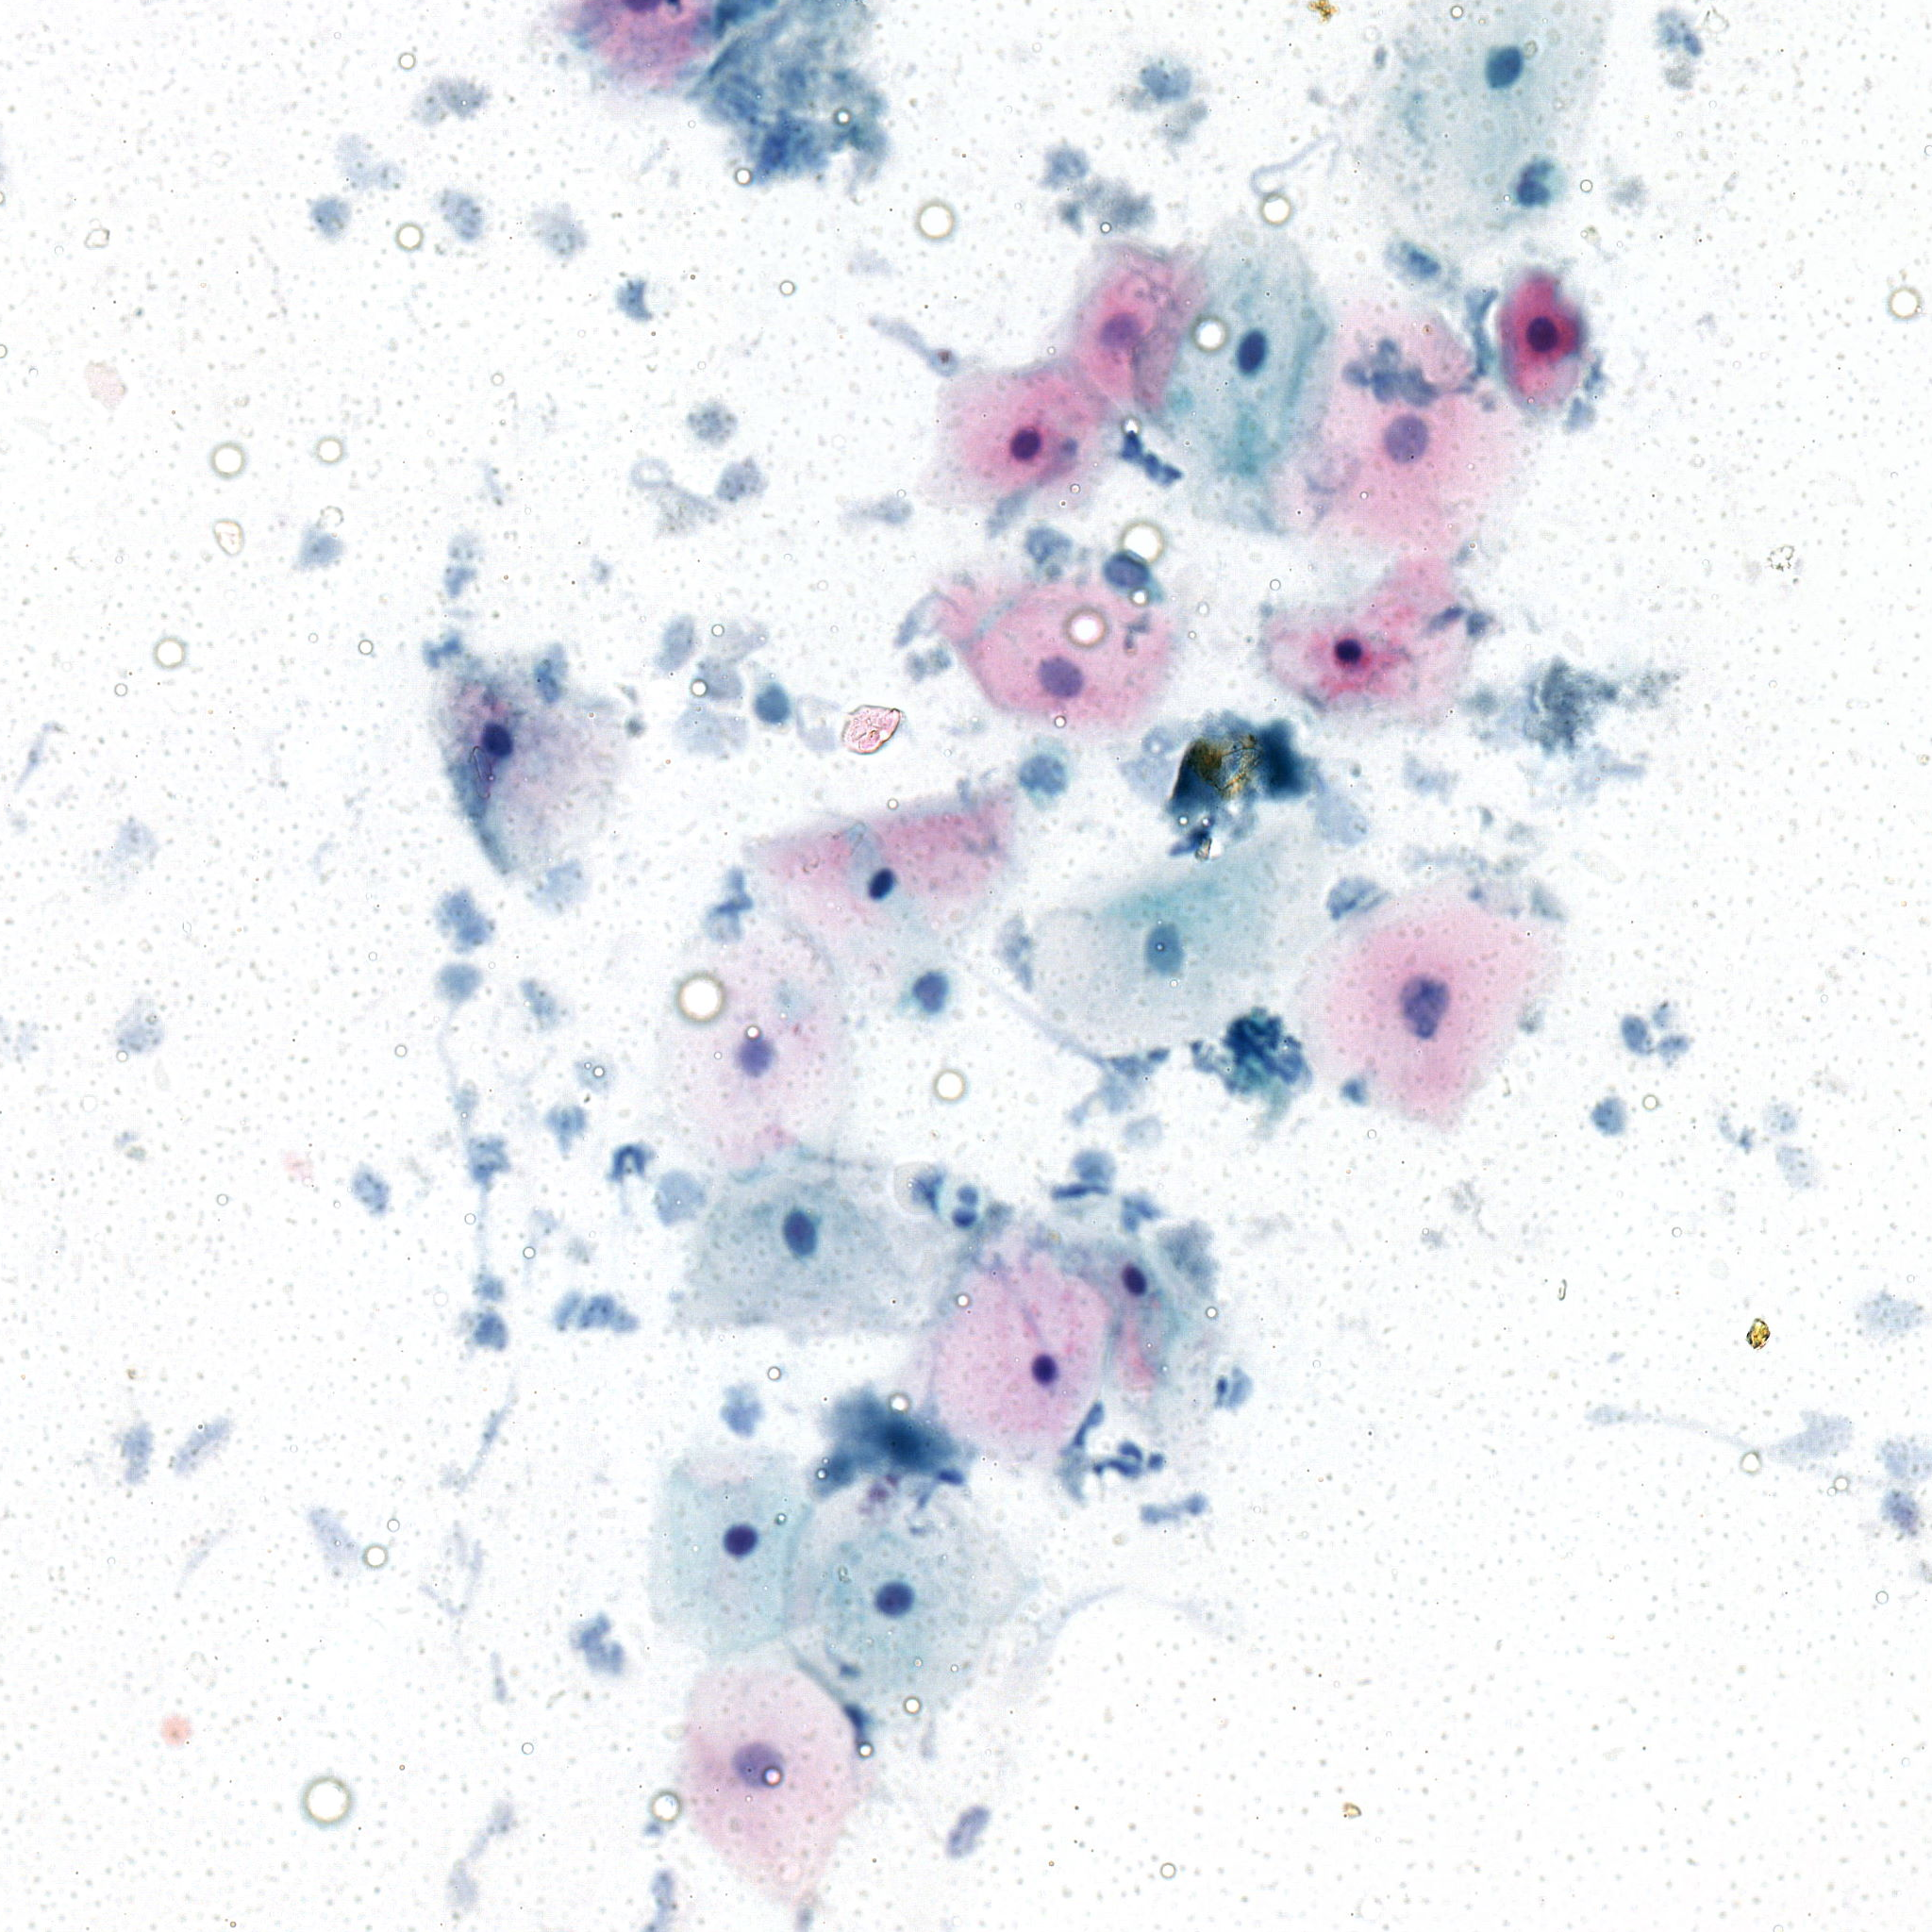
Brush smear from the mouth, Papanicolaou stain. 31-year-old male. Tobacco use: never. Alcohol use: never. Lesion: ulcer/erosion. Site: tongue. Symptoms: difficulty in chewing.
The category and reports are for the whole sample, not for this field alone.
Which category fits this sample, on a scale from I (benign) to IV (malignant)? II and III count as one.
Category II or III: mild changes up to atypical or suspicious cells, not definitely malignant.
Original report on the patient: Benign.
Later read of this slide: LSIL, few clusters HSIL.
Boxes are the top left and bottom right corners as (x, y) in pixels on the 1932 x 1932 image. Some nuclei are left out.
Nuclei: (1103, 315), (1141, 346); (1526, 316), (1558, 352); (1236, 330), (1266, 373); (1384, 415), (1428, 461); (1009, 427), (1041, 459); (1334, 639), (1362, 663); (1037, 656), (1086, 699); (481, 724), (514, 756); (867, 867), (895, 899); (1145, 923), (1183, 979); (1396, 977), (1451, 1039); (737, 1025), (773, 1075); (782, 1210), (816, 1257); (1122, 1264), (1146, 1294); (1031, 1354), (1058, 1385); (723, 1524), (758, 1557); (875, 1581), (913, 1615); (734, 1746), (781, 1784)